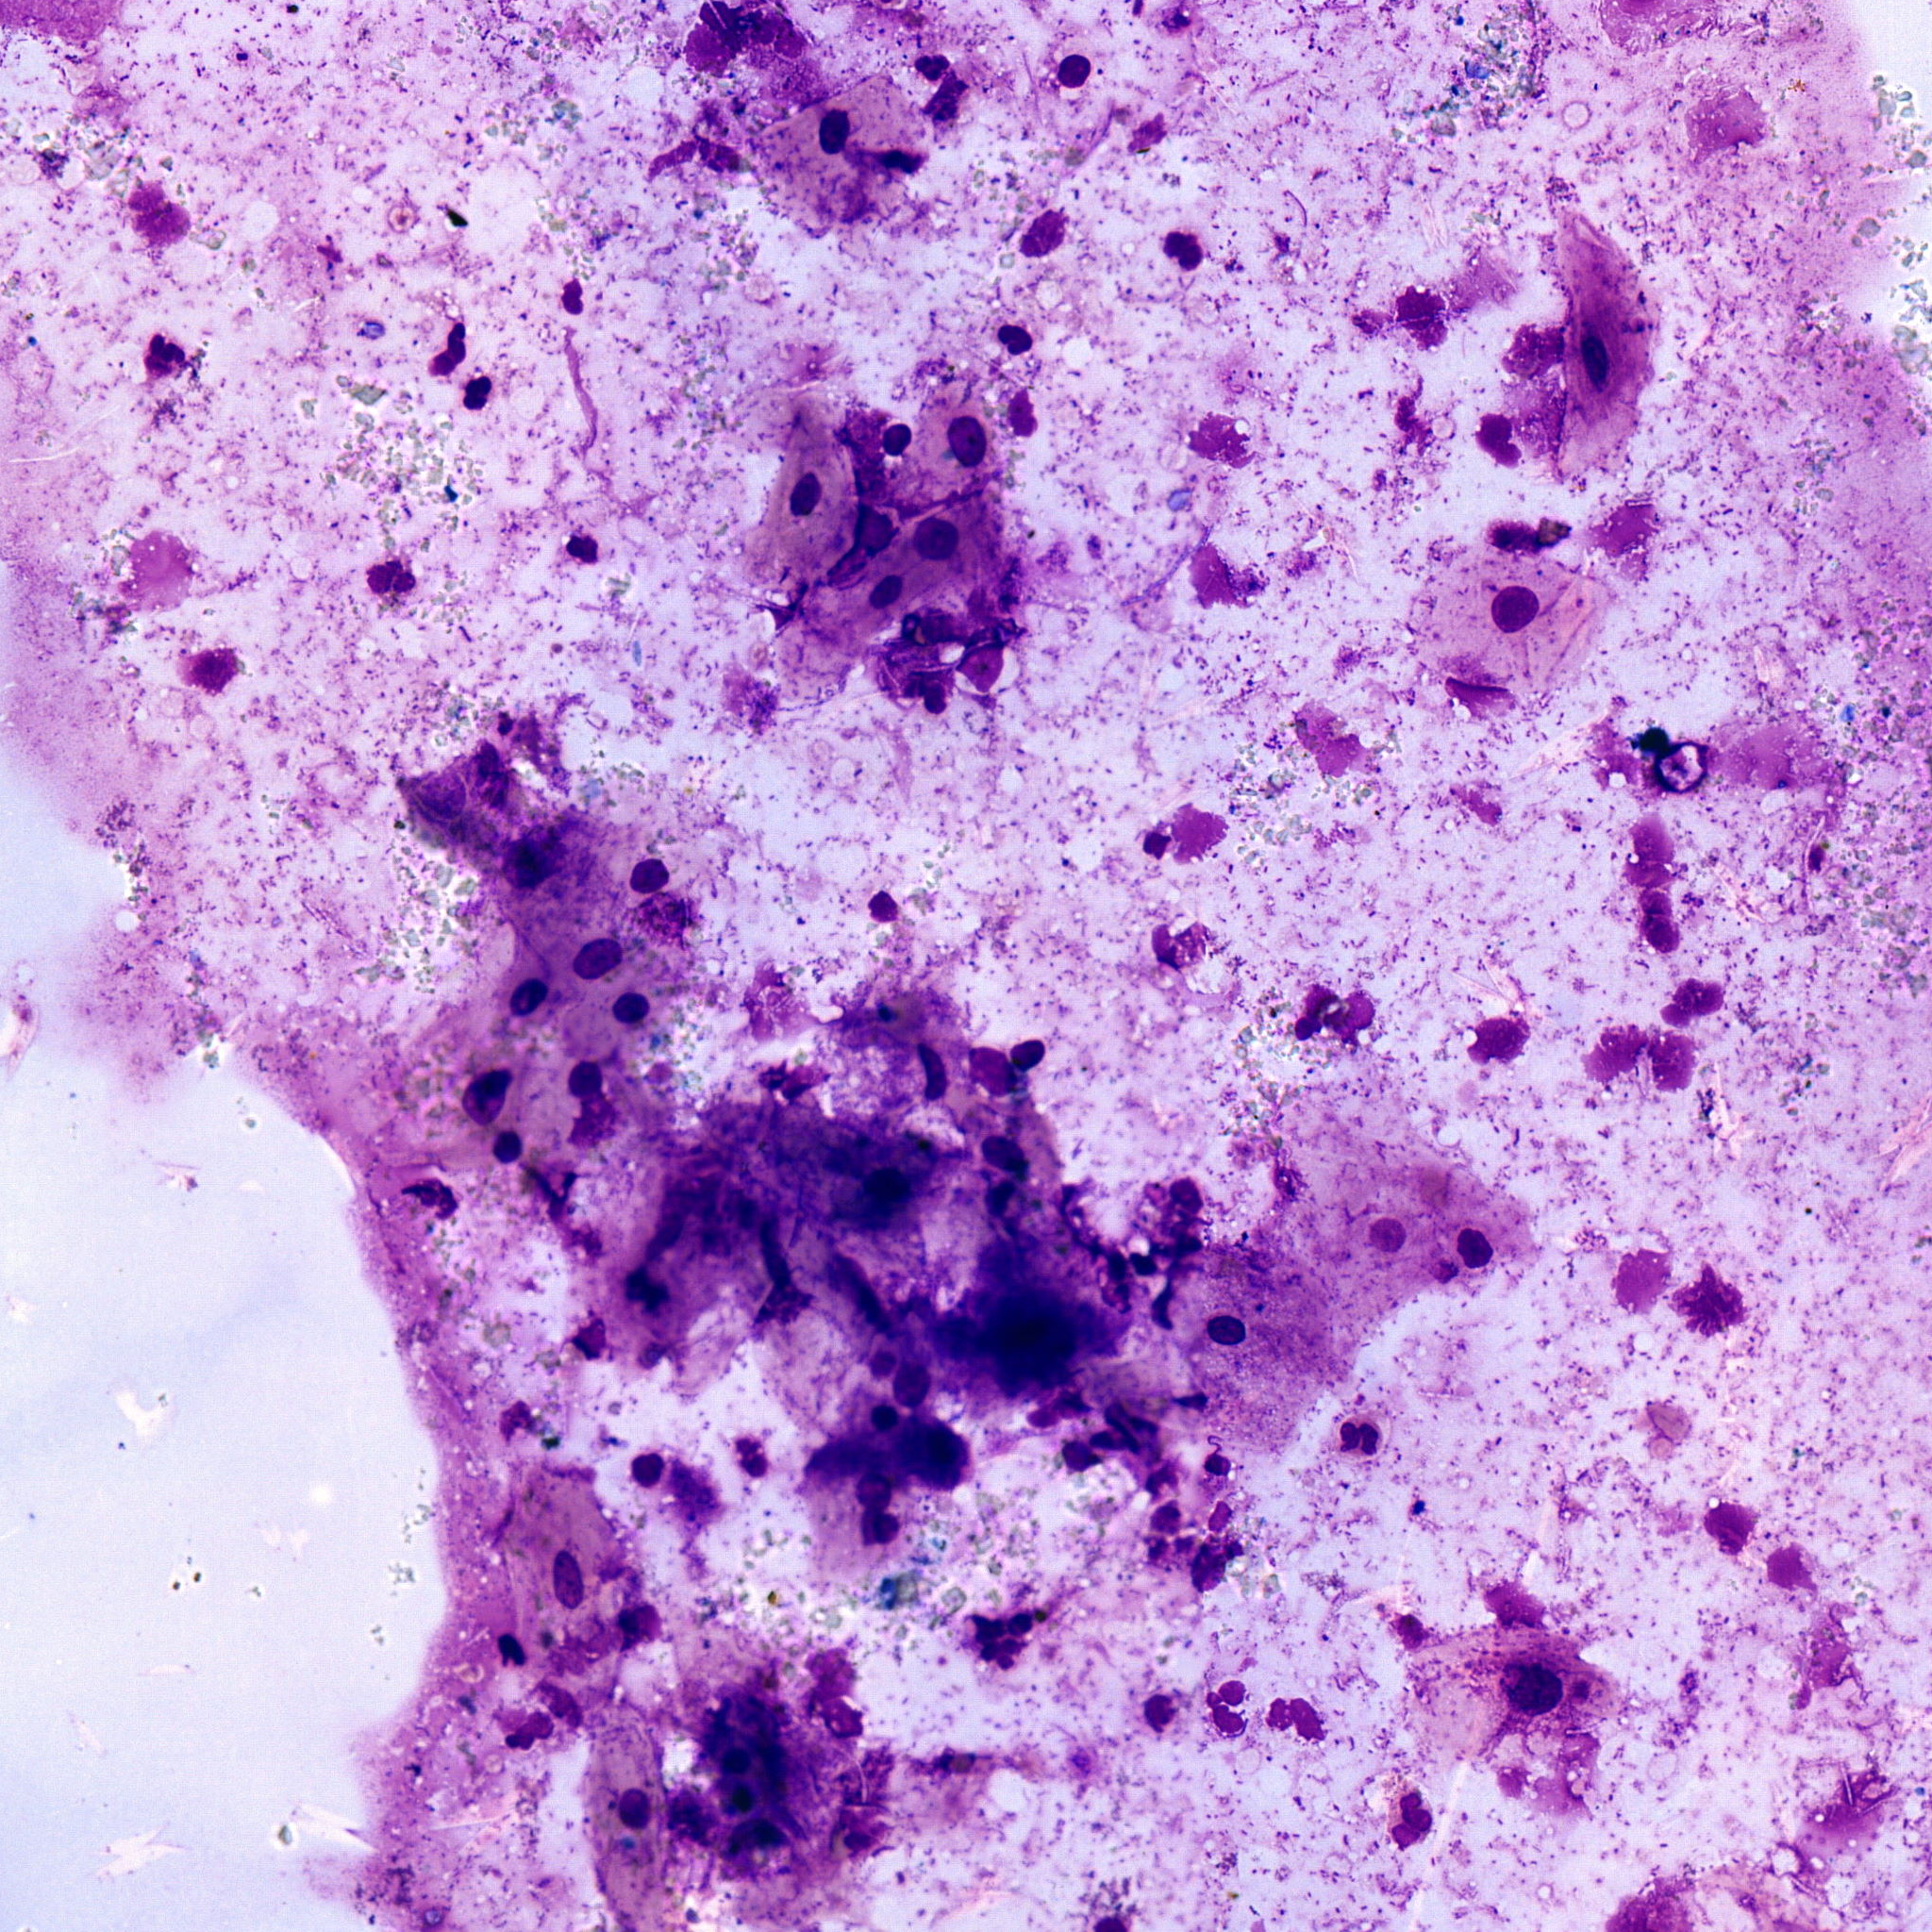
Cells brushed from the oral mucosa, May-Grünwald-Giemsa stain.
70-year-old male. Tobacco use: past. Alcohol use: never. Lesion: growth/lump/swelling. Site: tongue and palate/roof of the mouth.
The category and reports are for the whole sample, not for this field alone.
Cytological category of the sample: IV of IV, malignant cells.
First report, for the patient: Squamous cell carcinoma.
Second report, for this slide: Enlarged nucleus, nuclear pleomorphism, N/C ratio, crumpled chromatin; SCC.
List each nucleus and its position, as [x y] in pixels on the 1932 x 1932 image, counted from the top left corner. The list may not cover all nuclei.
Nuclei: [1074 70]; [834 132]; [1595 362]; [897 440]; [967 442]; [805 493]; [936 540]; [885 591]; [1515 609]; [534 864]; [649 876]; [598 958]; [529 998]; [631 1008]; [586 1079]; [483 1099]; [1004 1155]; [887 1185]; [1387 1235]; [1475 1249]; [1225 1330]; [911 1384]; [568 1579]; [1537 1692]; [735 1761]; [634 1807]